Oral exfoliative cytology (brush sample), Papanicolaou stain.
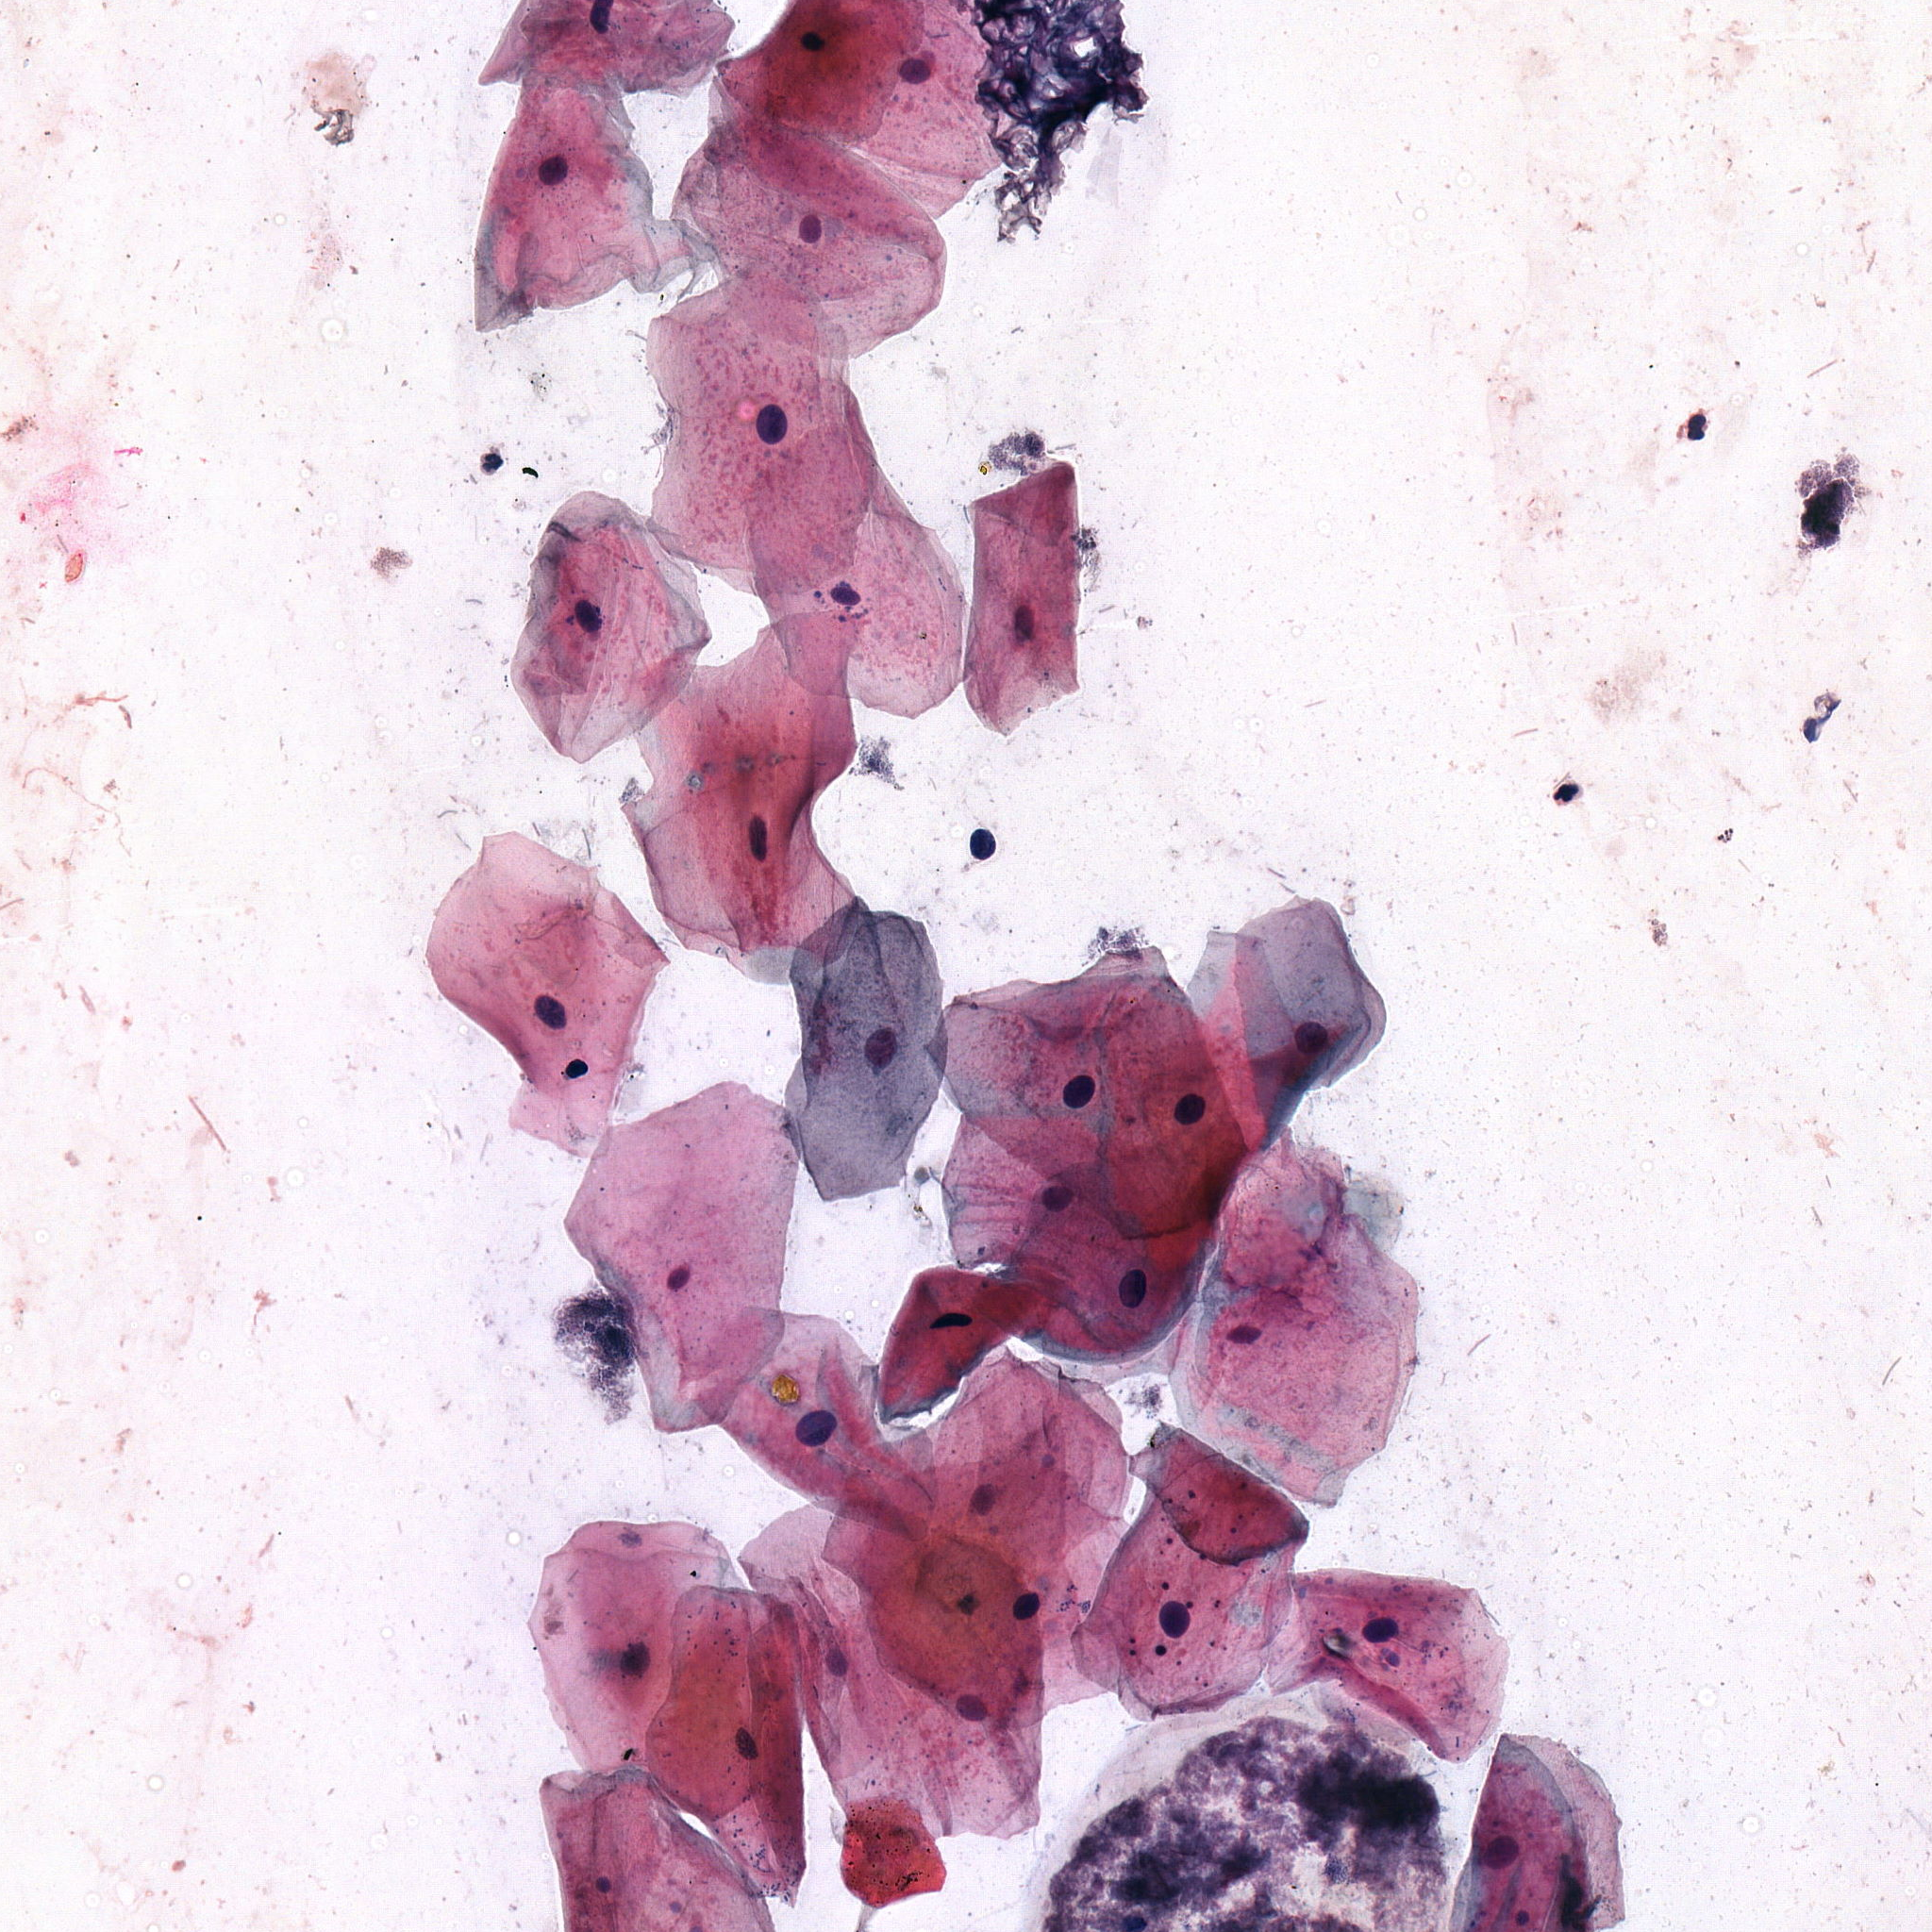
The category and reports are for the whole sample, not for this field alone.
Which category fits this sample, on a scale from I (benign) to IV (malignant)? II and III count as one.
Category I: benign squamous cells without atypia.
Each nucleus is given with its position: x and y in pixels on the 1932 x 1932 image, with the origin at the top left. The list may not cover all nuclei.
Nuclei: x=602, y=17; x=916, y=72; x=554, y=170; x=810, y=228; x=772, y=423; x=845, y=596; x=588, y=616; x=1026, y=625; x=758, y=840; x=550, y=1013; x=1312, y=1037; x=883, y=1049; x=1079, y=1092; x=1190, y=1110; x=1058, y=1200; x=679, y=1277; x=1133, y=1288; x=951, y=1321; x=1243, y=1335; x=816, y=1429; x=983, y=1499; x=1026, y=1606; x=1175, y=1619; x=1381, y=1630; x=635, y=1660; x=836, y=1662; x=972, y=1707; x=747, y=1743; x=1501, y=1851
Original report on the patient: Normal.
Later read of this slide: NILM.